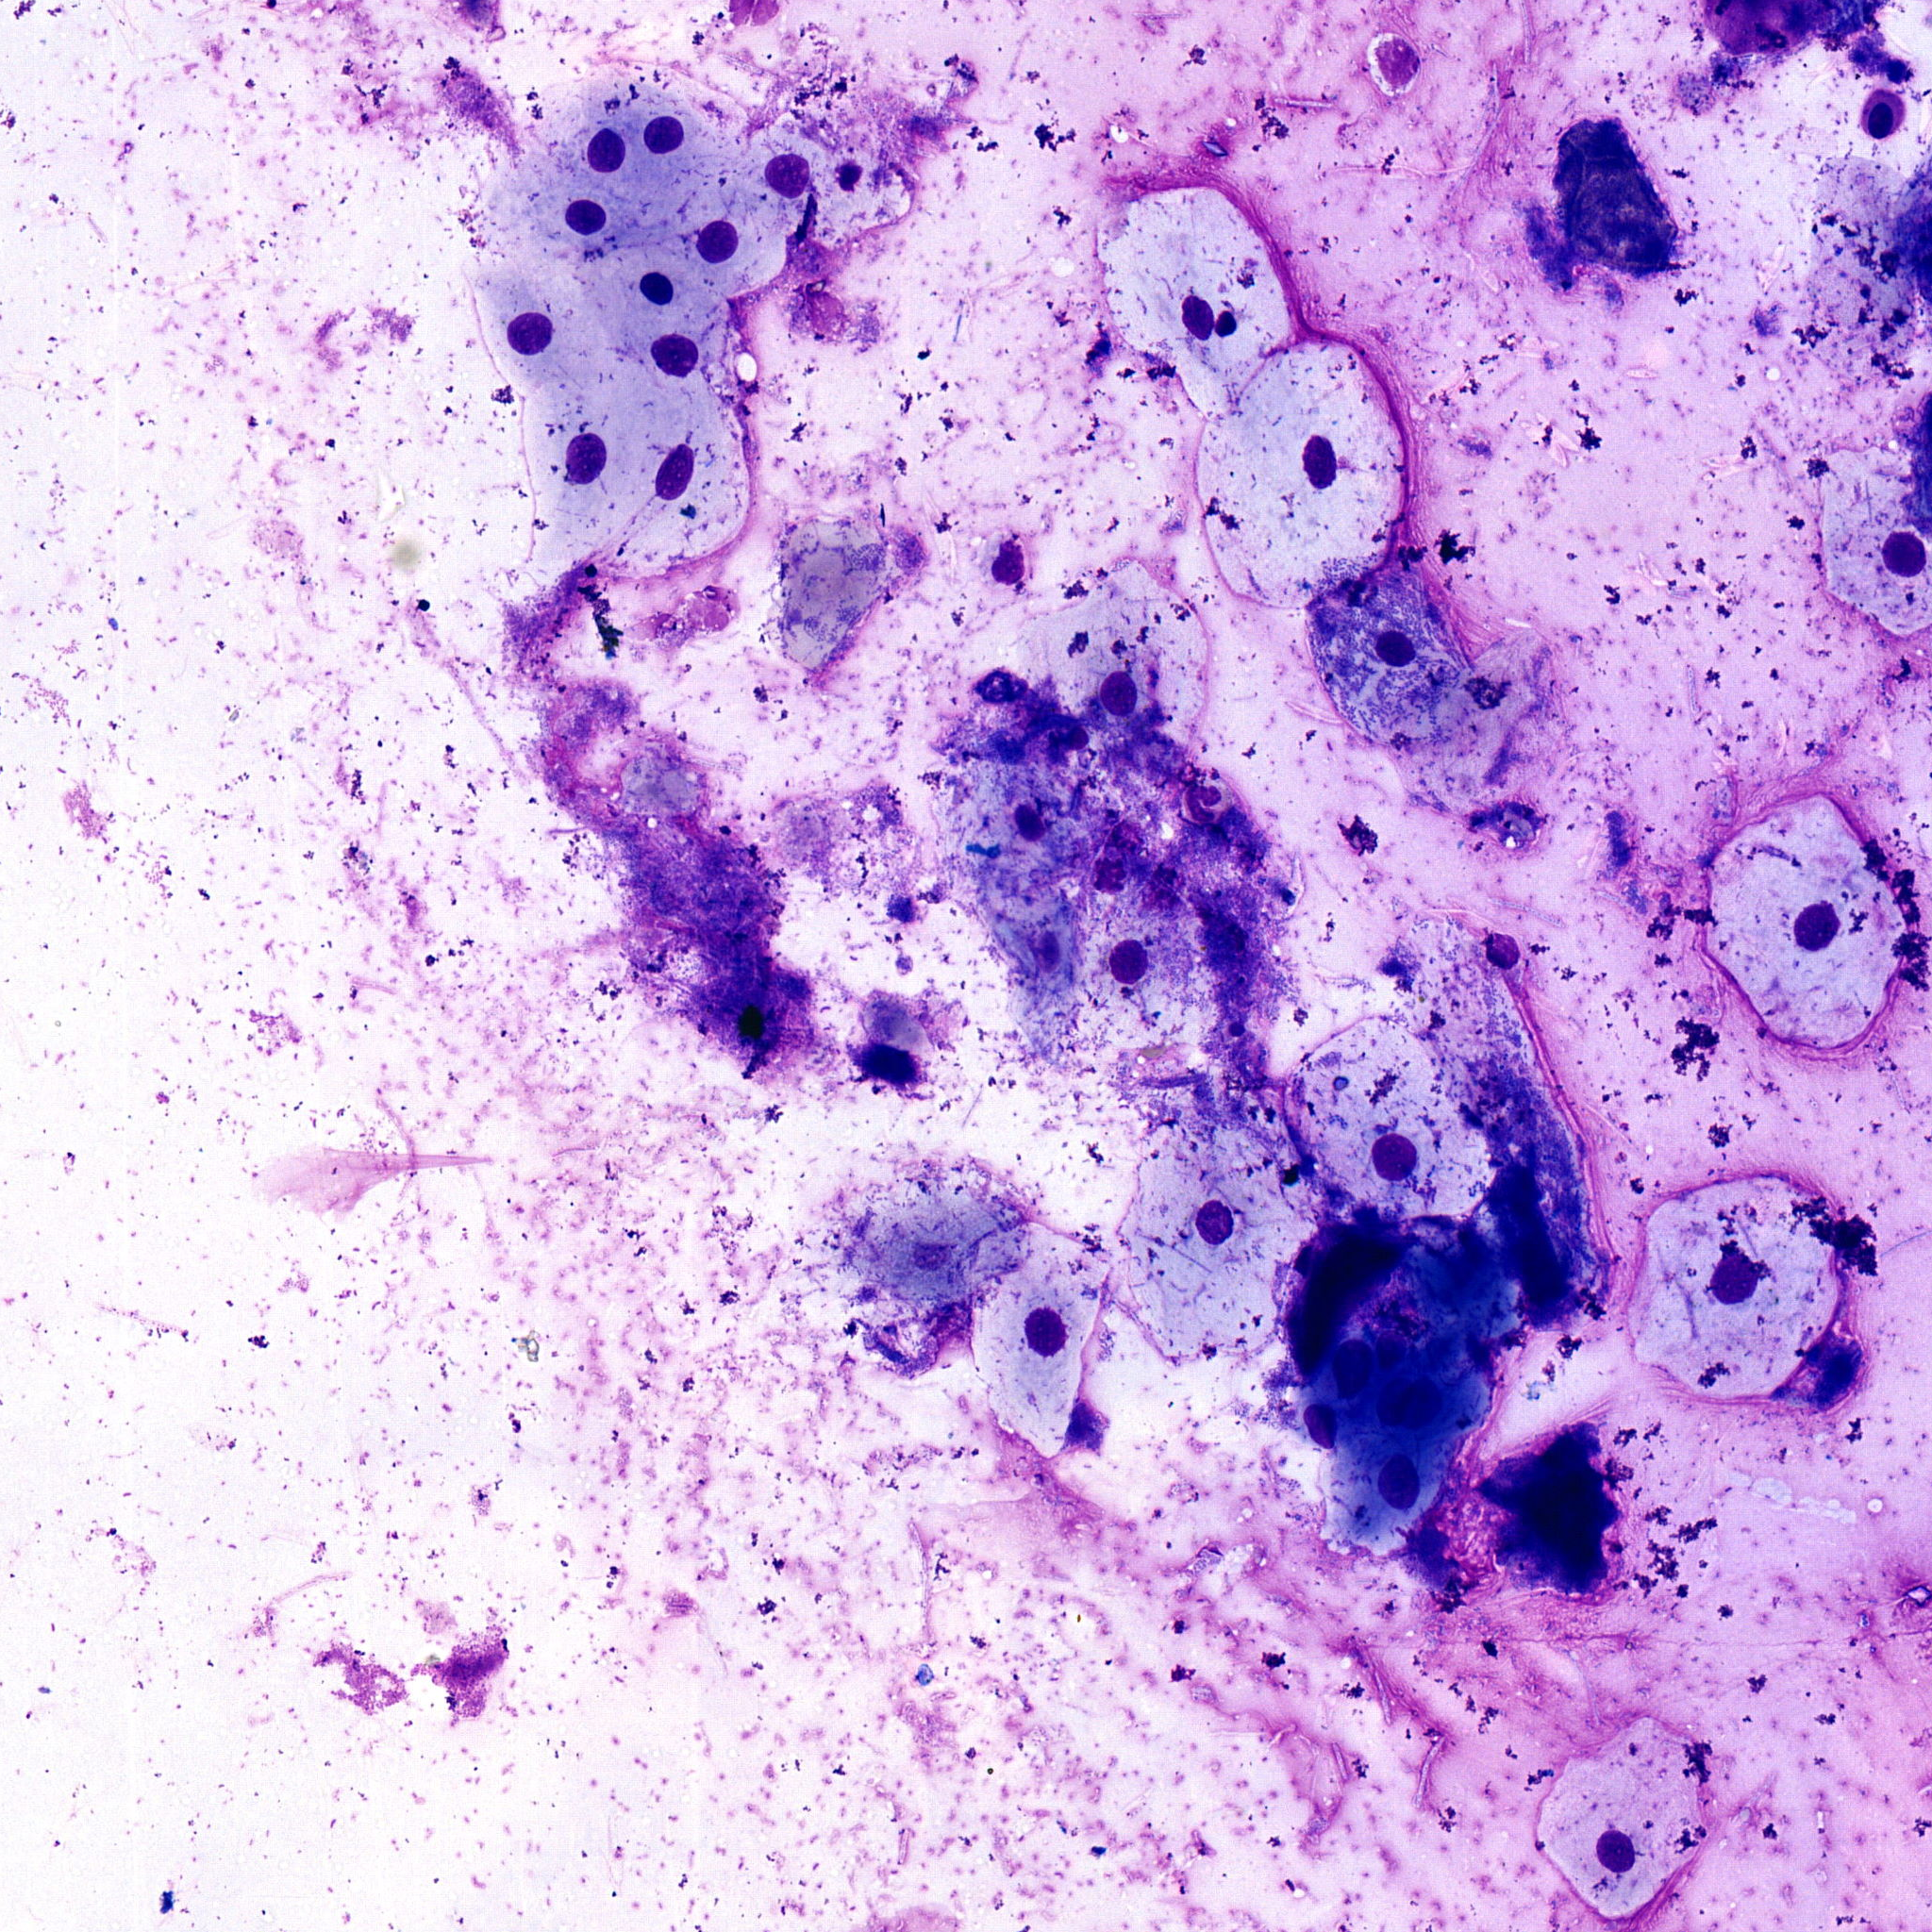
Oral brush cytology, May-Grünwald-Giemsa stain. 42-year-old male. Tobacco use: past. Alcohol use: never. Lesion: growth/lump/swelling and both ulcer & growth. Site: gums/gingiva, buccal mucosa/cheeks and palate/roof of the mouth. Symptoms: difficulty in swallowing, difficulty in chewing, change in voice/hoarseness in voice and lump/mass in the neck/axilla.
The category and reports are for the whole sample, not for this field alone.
Sample category II or III (scale I to IV): mild changes up to atypical or suspicious cells, not definitely malignant.
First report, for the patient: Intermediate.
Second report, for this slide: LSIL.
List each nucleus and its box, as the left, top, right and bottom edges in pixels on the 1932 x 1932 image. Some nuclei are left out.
Nuclei: left=1868, top=102, right=1894, bottom=138; left=643, top=116, right=683, bottom=153; left=587, top=128, right=625, bottom=172; left=764, top=154, right=808, bottom=197; left=835, top=161, right=861, bottom=191; left=564, top=200, right=605, bottom=235; left=695, top=220, right=738, bottom=262; left=640, top=272, right=673, bottom=304; left=1181, top=294, right=1214, bottom=341; left=507, top=312, right=552, bottom=354; left=650, top=332, right=698, bottom=376; left=563, top=433, right=606, bottom=484; left=1302, top=435, right=1338, bottom=489; left=655, top=444, right=696, bottom=499; left=1881, top=532, right=1925, bottom=576; left=1375, top=631, right=1415, bottom=665; left=1100, top=671, right=1136, bottom=715; left=1015, top=803, right=1041, bottom=841; left=1793, top=900, right=1840, bottom=951; left=1039, top=929, right=1060, bottom=967; left=1108, top=940, right=1147, bottom=984; left=860, top=1042, right=916, bottom=1084; left=1371, top=1133, right=1416, bottom=1181; left=1195, top=1200, right=1232, bottom=1244; left=912, top=1243, right=951, bottom=1269; left=1707, top=1252, right=1760, bottom=1304; left=1024, top=1306, right=1067, bottom=1356; left=1334, top=1342, right=1371, bottom=1396; left=1402, top=1379, right=1441, bottom=1430; left=1378, top=1455, right=1418, bottom=1512; left=1596, top=1830, right=1634, bottom=1873